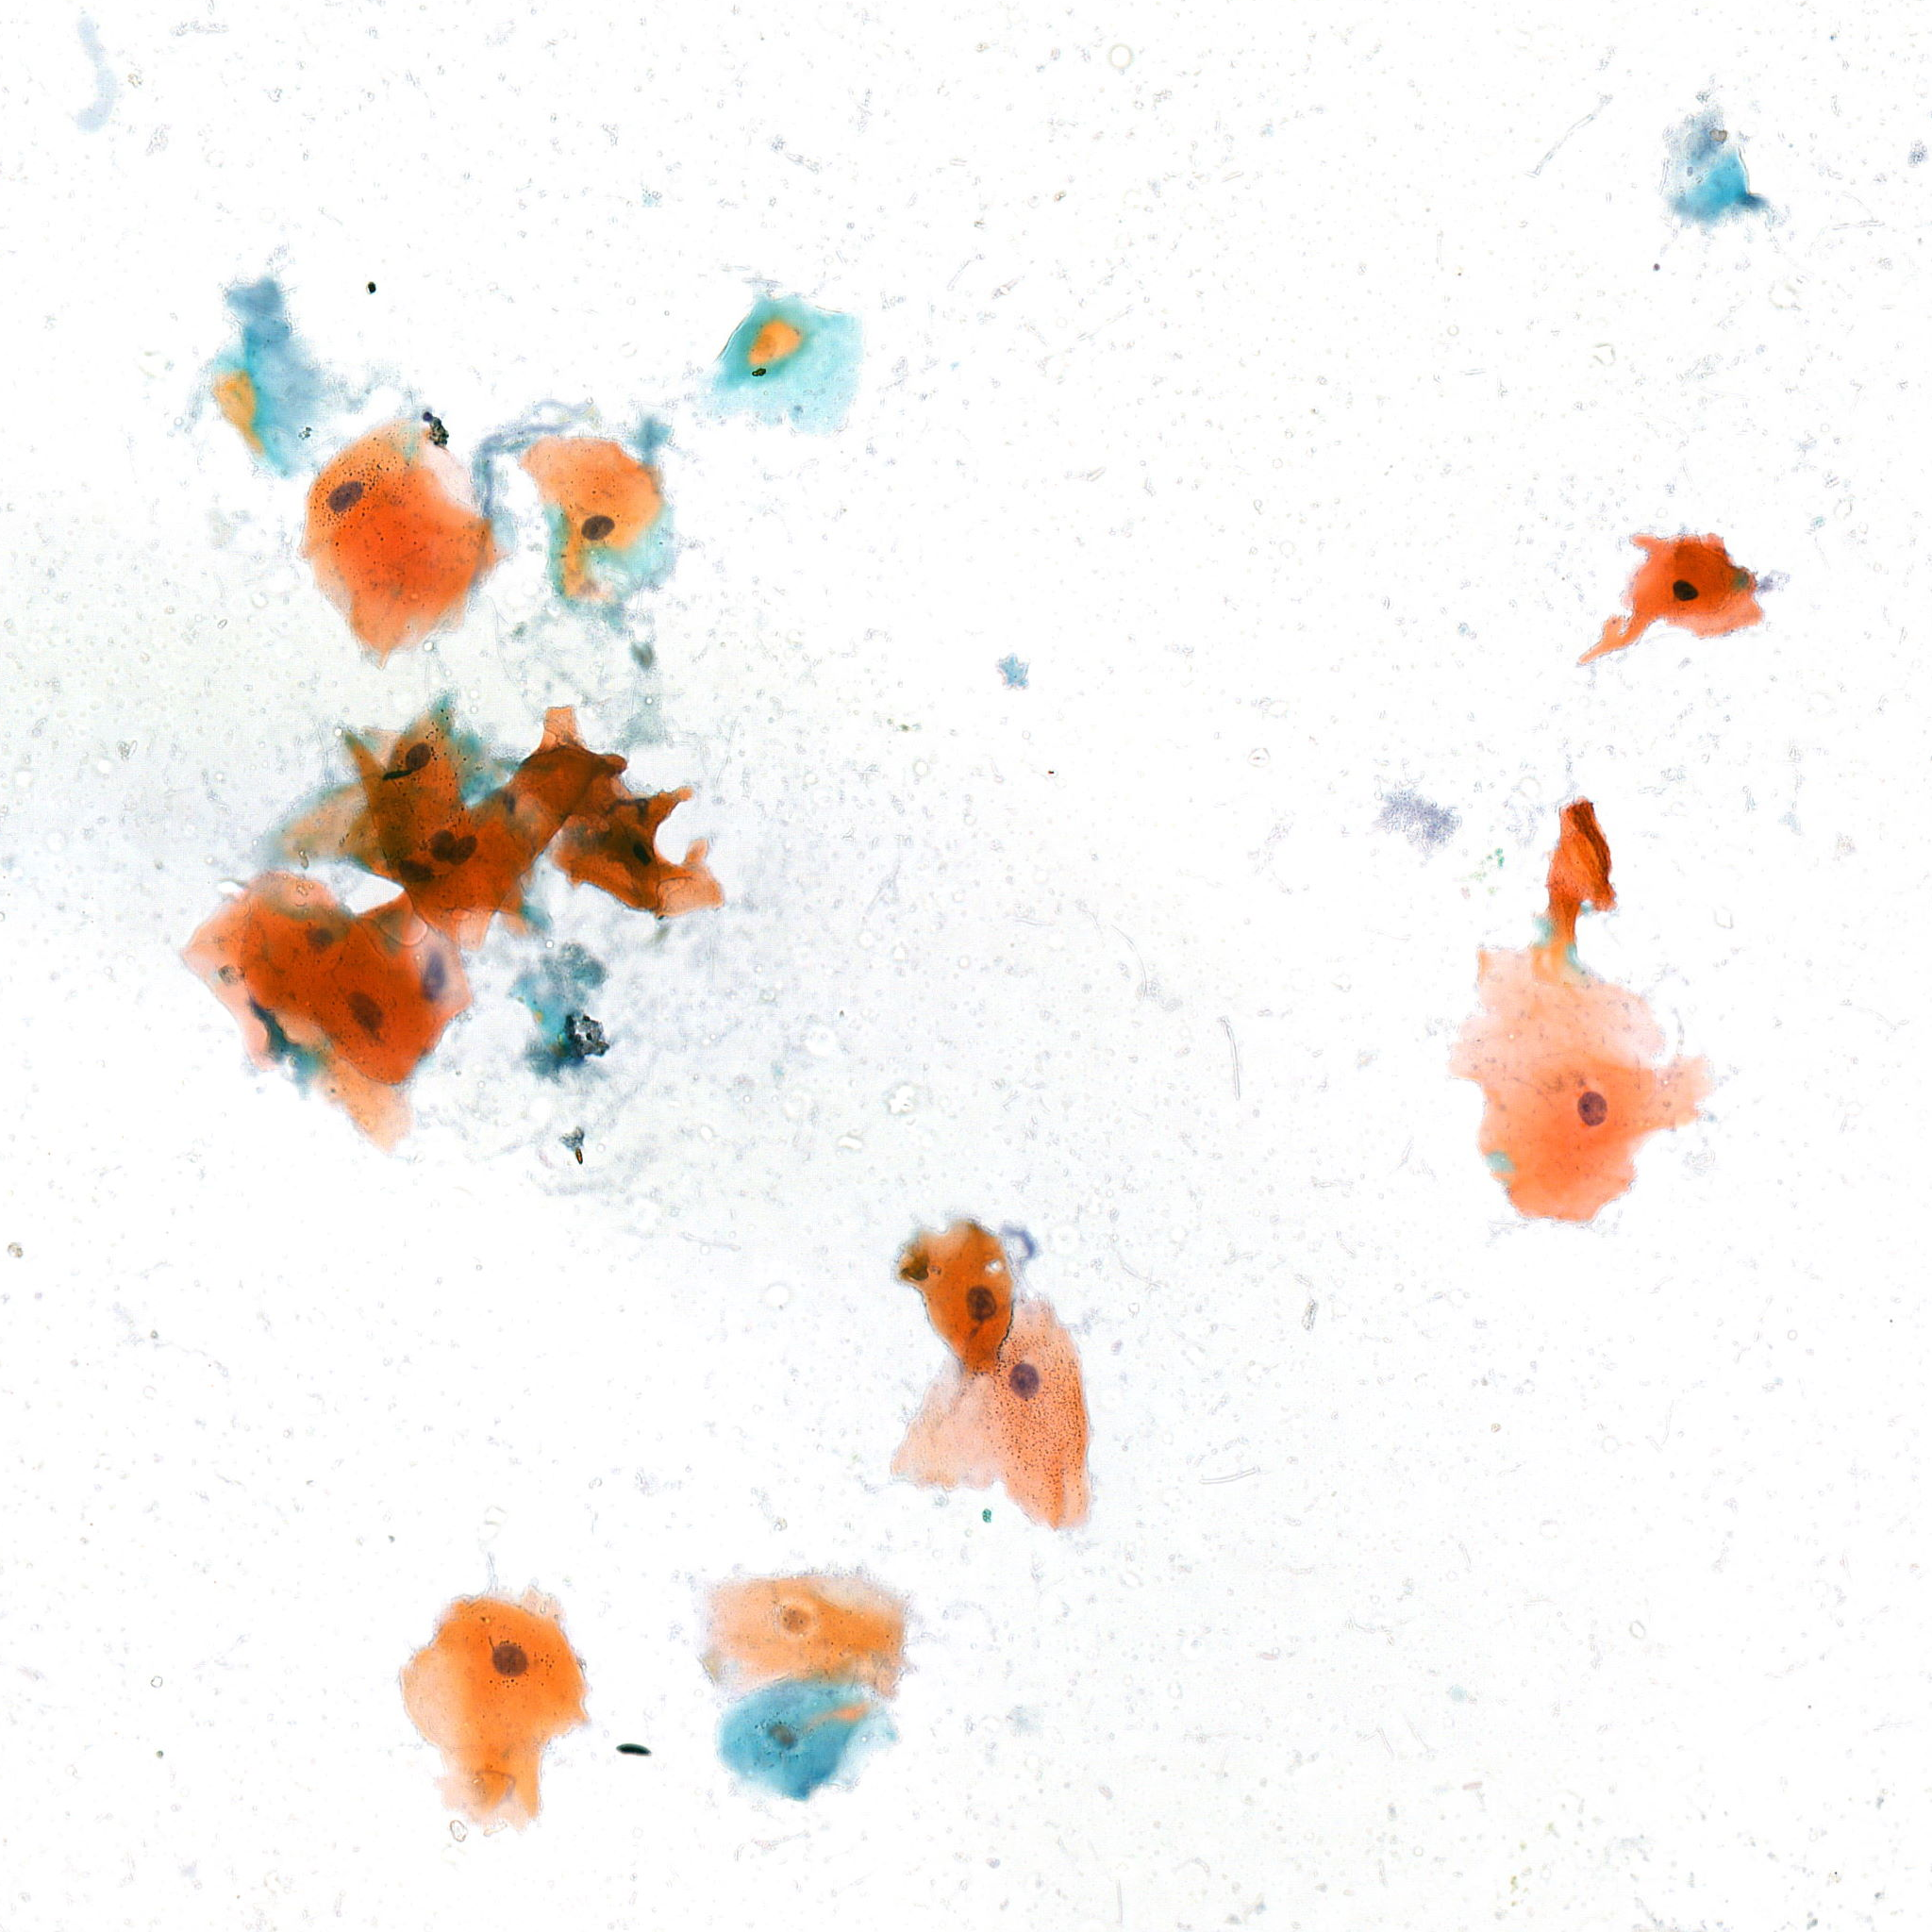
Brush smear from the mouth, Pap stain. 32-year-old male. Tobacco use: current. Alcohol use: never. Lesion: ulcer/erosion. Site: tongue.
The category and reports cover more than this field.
Sample category I (scale I to IV): normal or benign squamous epithelial cells, no cytological atypia.
First report, for the patient: Normal.
Second report, for this slide: NILM.
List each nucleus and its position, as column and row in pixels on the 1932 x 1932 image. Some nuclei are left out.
Nuclei: column 346, row 497; column 599, row 527; column 1686, row 590; column 418, row 757; column 443, row 845; column 463, row 849; column 416, row 872; column 320, row 939; column 365, row 1012; column 1592, row 1108; column 981, row 1305; column 1023, row 1382; column 796, row 1617; column 510, row 1660; column 784, row 1737